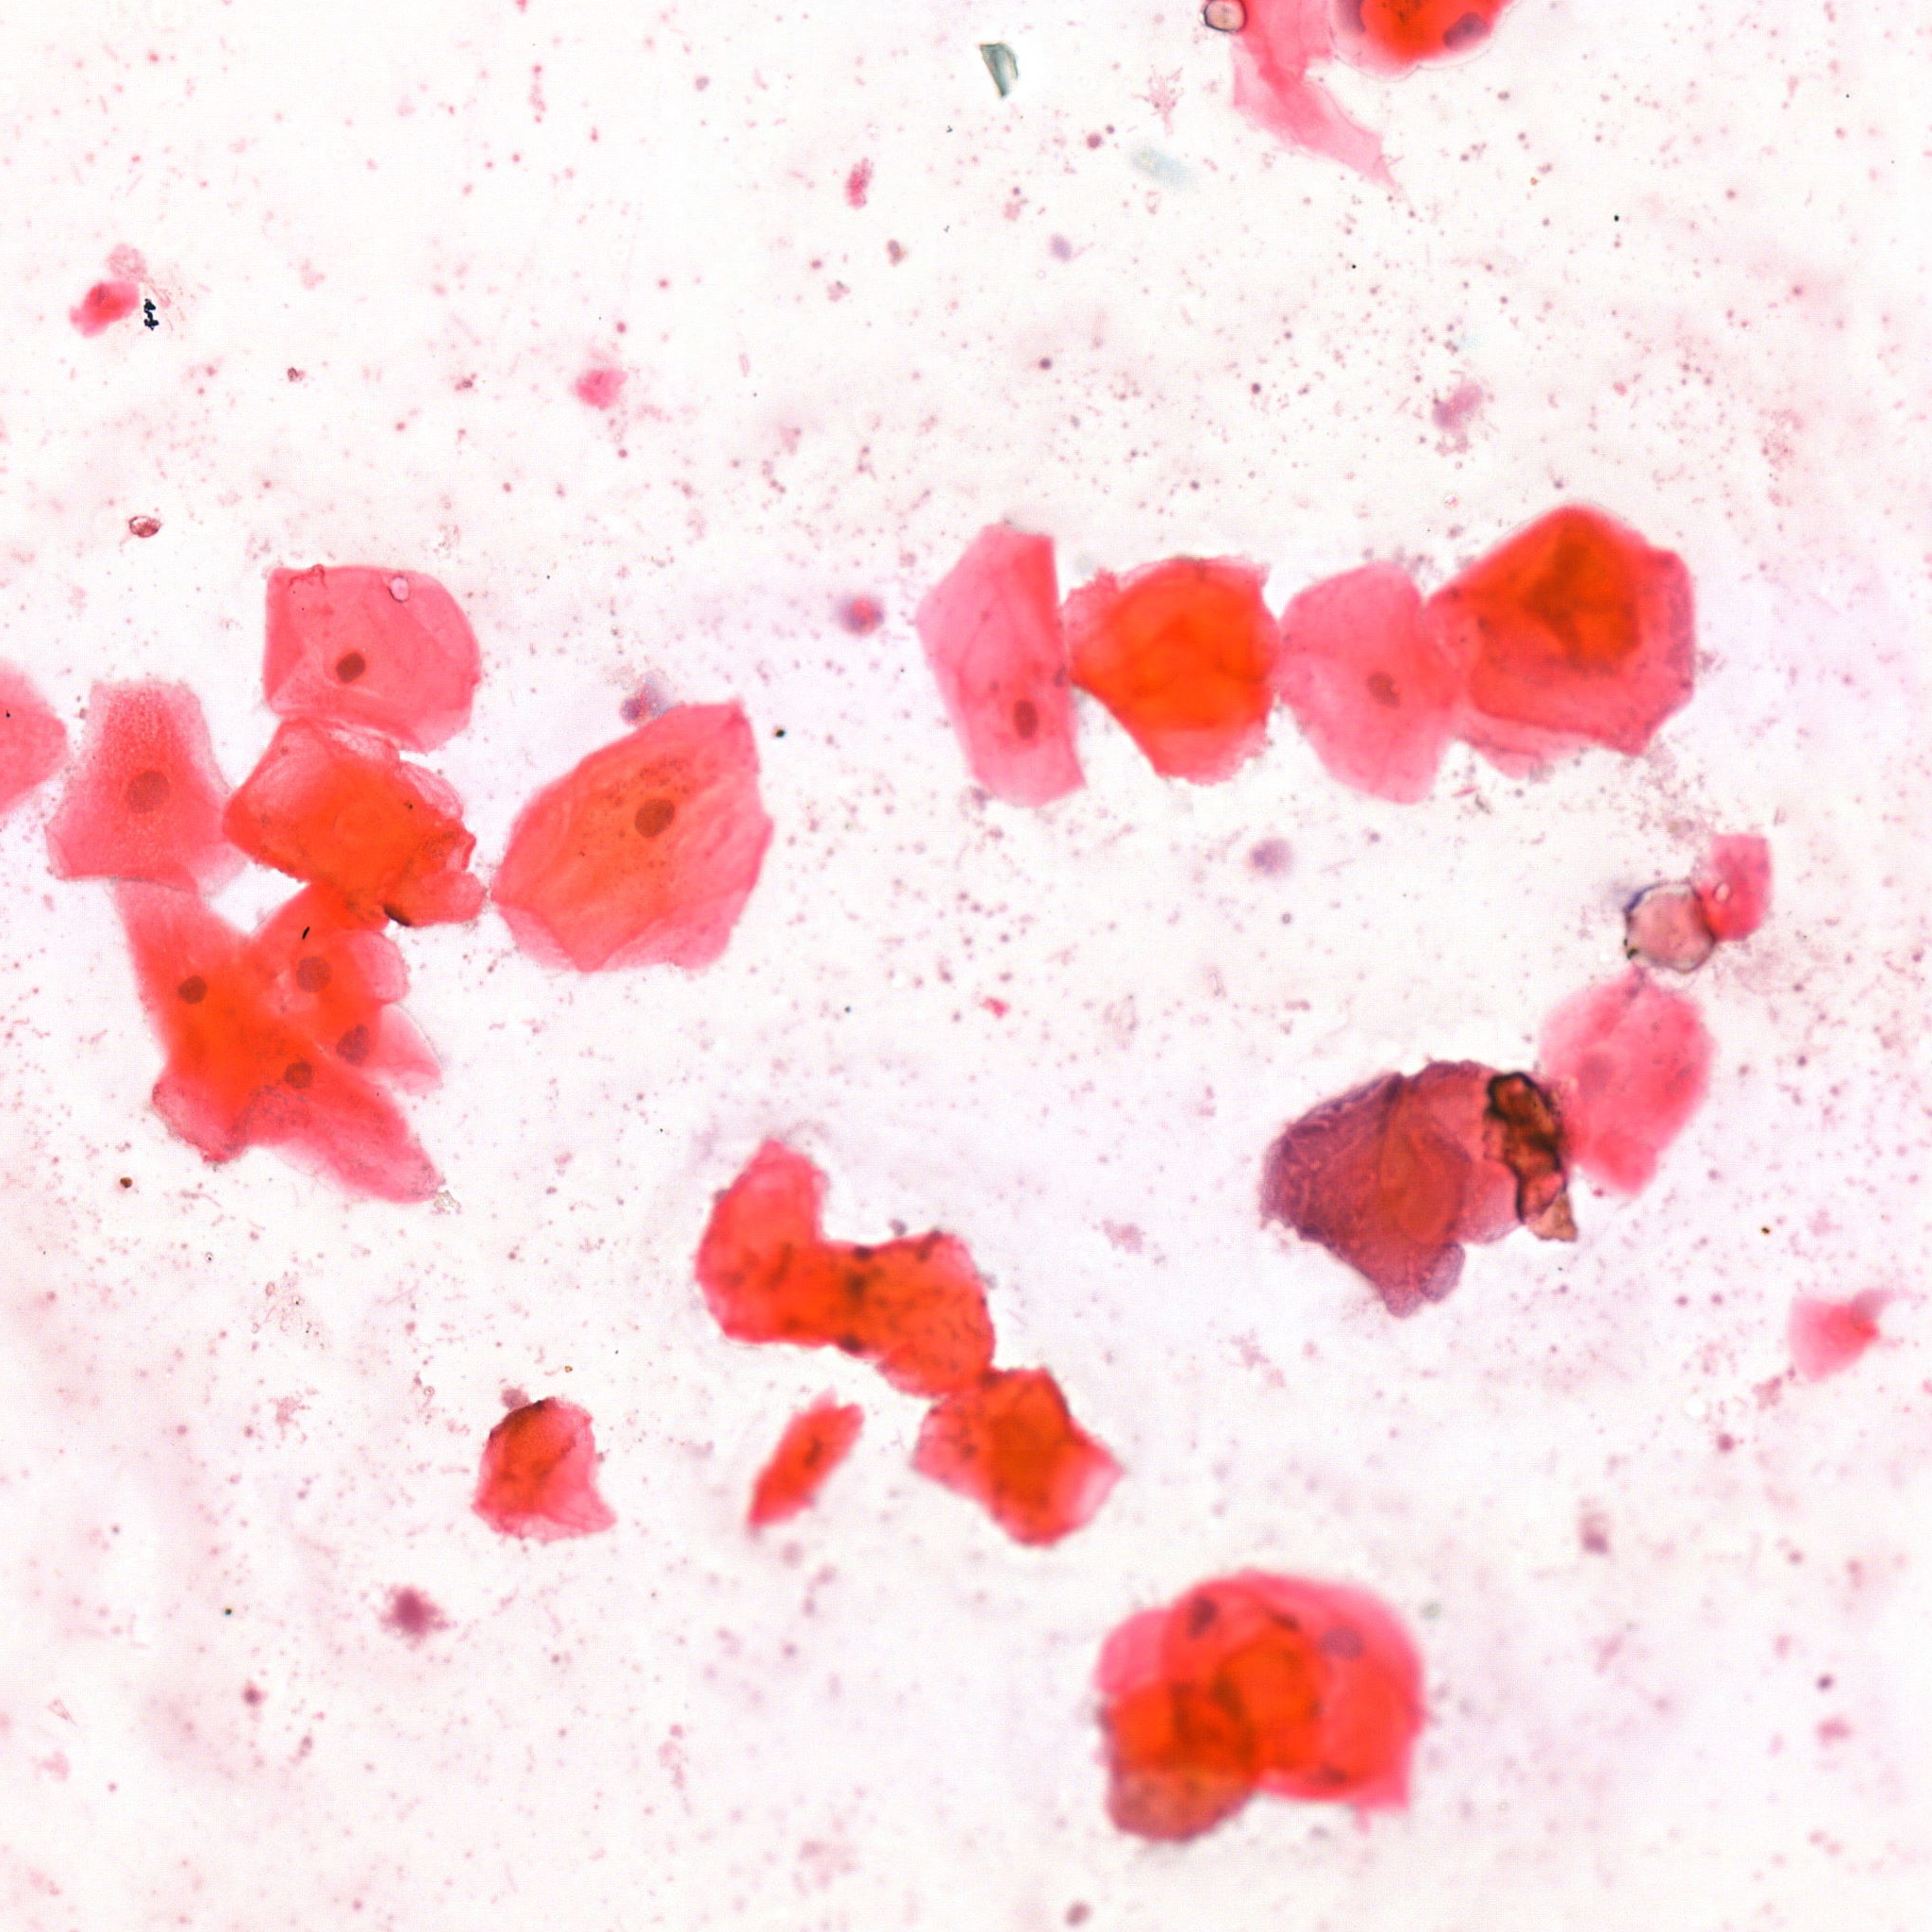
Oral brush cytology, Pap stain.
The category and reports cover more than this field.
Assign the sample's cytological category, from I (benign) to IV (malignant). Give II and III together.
Category IV: malignant cells.
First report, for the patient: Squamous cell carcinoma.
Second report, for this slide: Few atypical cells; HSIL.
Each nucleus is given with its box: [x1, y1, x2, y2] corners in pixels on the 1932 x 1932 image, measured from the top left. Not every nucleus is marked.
Nuclei: [334, 650, 366, 685]; [1370, 675, 1400, 708]; [1013, 700, 1038, 741]; [122, 773, 171, 814]; [634, 796, 677, 839]; [294, 956, 330, 993]; [179, 977, 204, 1004]; [337, 1024, 371, 1066]; [286, 1062, 313, 1090]